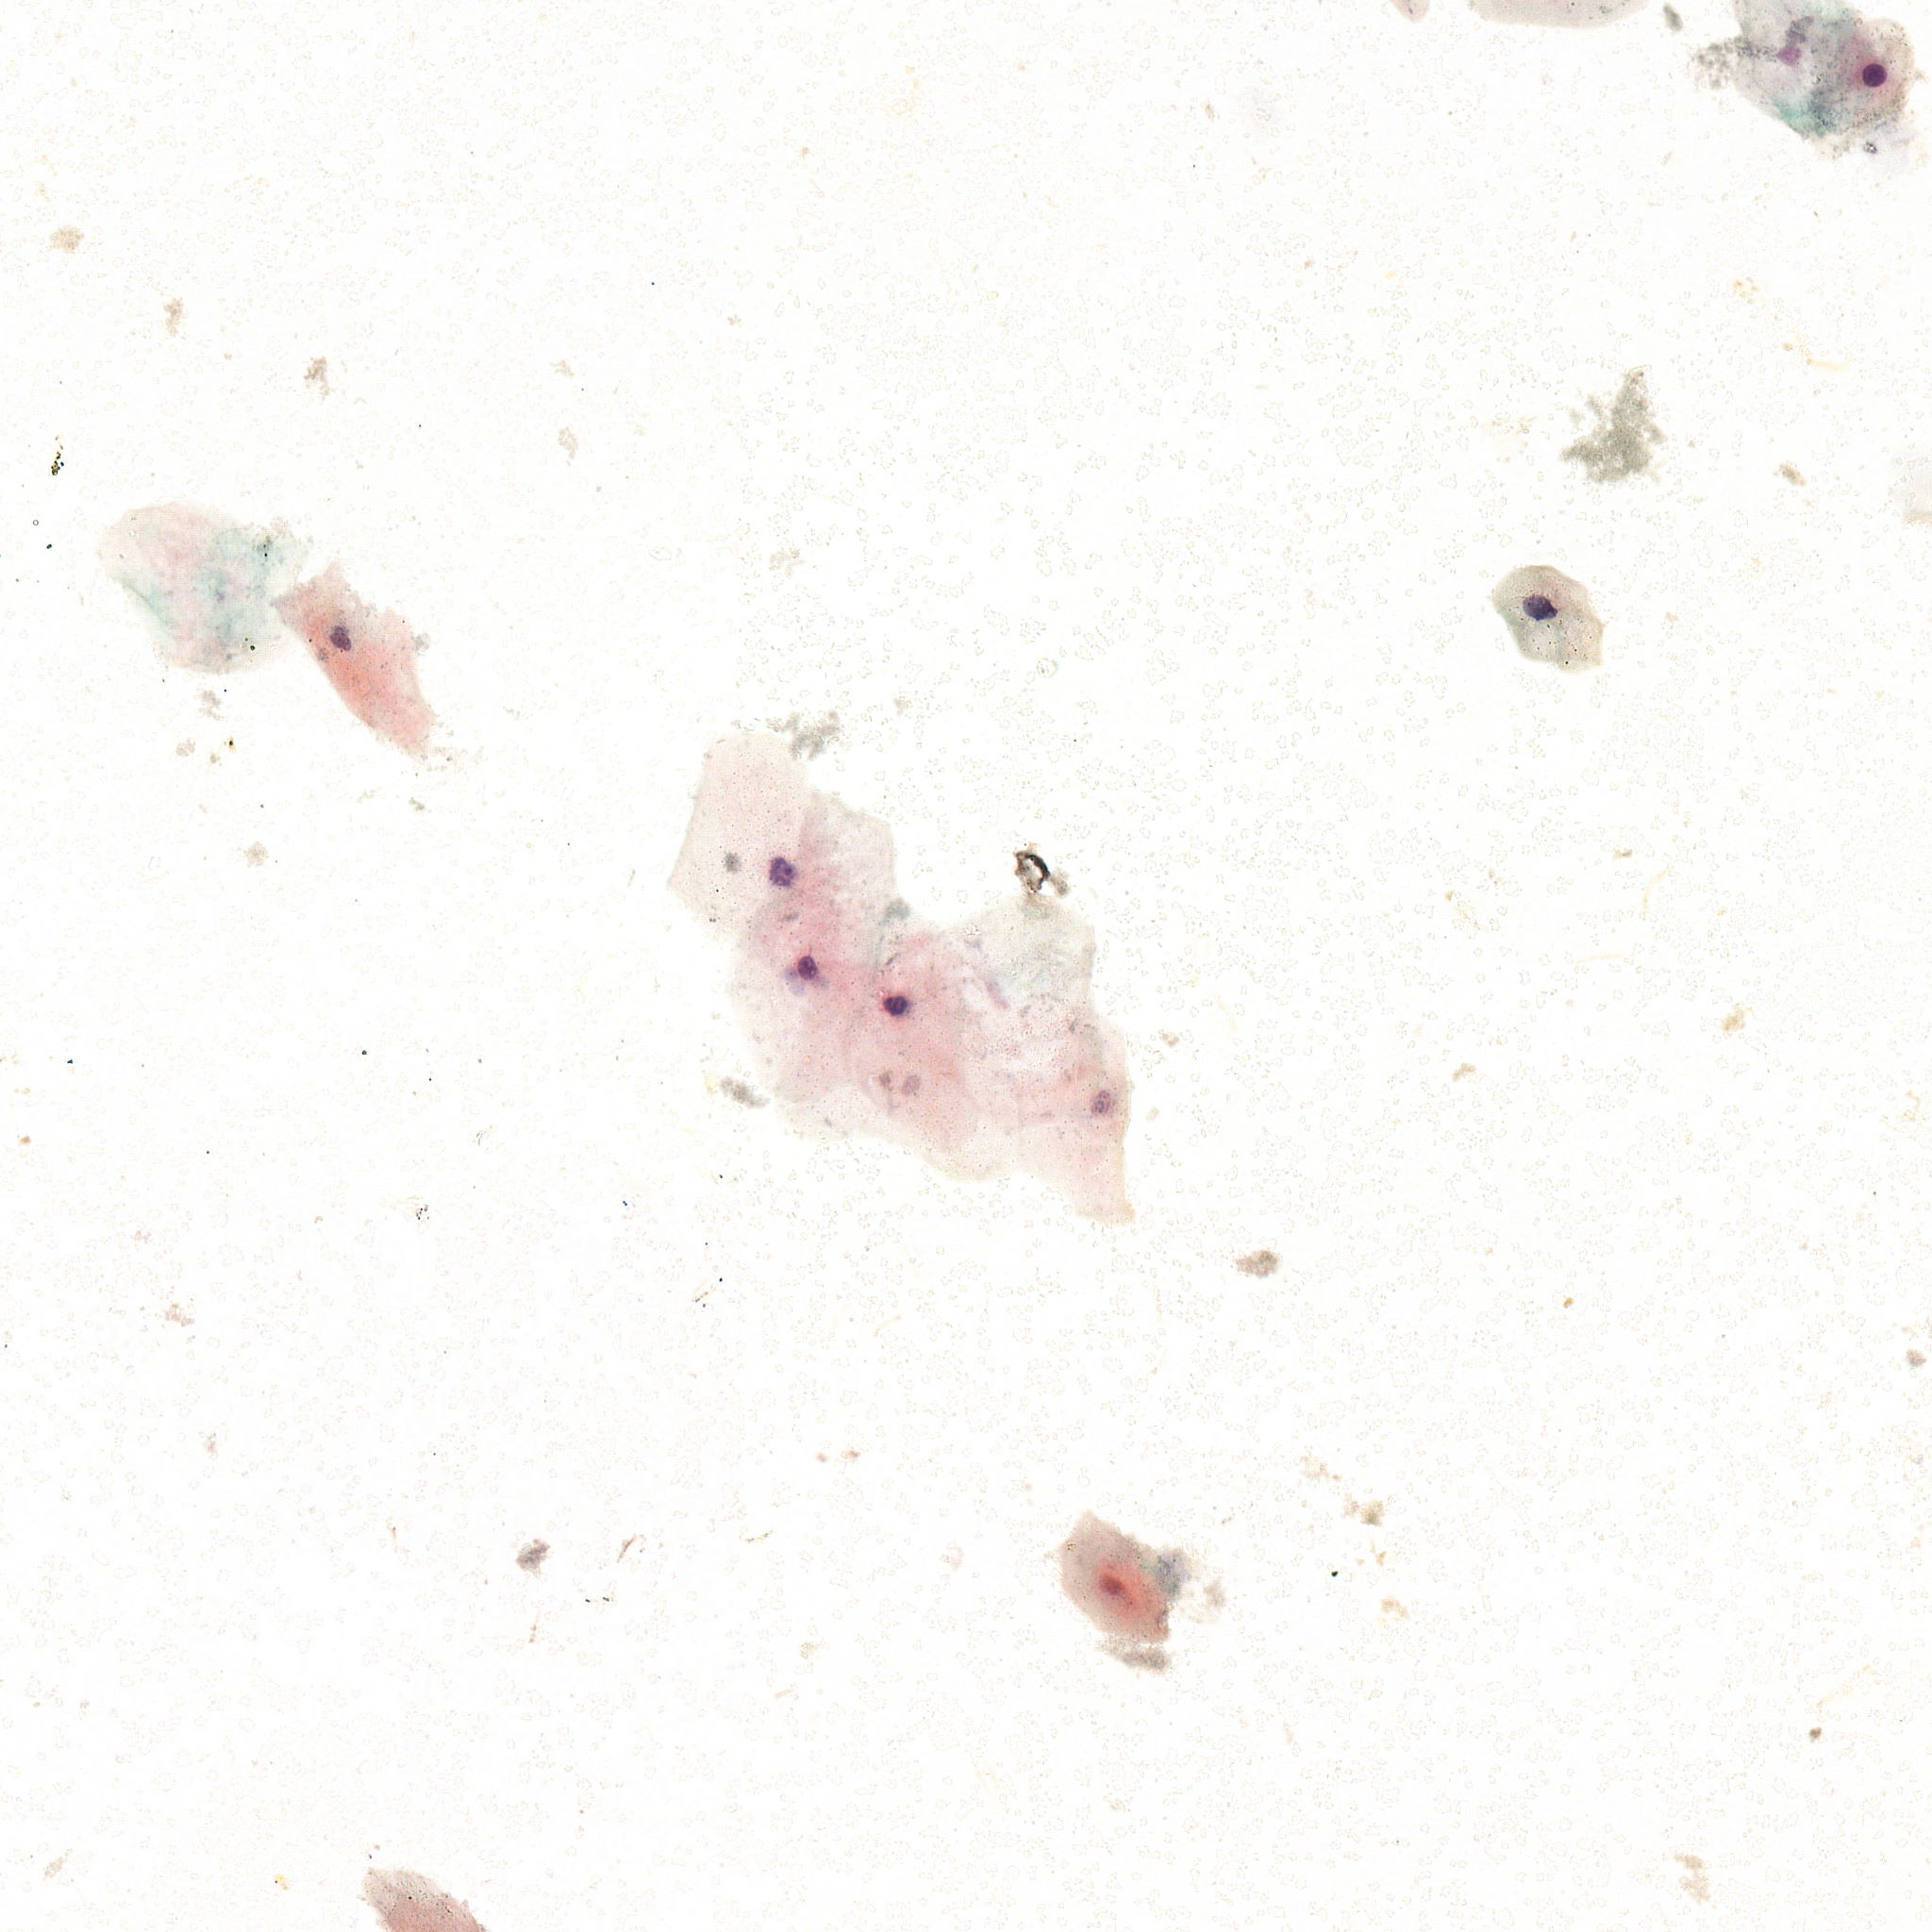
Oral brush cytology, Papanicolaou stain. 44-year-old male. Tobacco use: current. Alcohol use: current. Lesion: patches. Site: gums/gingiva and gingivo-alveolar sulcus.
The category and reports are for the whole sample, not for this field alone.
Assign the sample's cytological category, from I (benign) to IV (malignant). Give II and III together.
Category I: normal or benign squamous epithelial cells, no cytological atypia.
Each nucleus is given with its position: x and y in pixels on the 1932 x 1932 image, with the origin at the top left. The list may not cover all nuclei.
Nuclei: x=1788, y=56; x=1874, y=76; x=1541, y=608; x=341, y=638; x=783, y=873; x=808, y=967; x=895, y=1006; x=1101, y=1103; x=1112, y=1584
First report, for the patient: Absence of atypical or abnormal cells.
Second report, for this slide: Normal.